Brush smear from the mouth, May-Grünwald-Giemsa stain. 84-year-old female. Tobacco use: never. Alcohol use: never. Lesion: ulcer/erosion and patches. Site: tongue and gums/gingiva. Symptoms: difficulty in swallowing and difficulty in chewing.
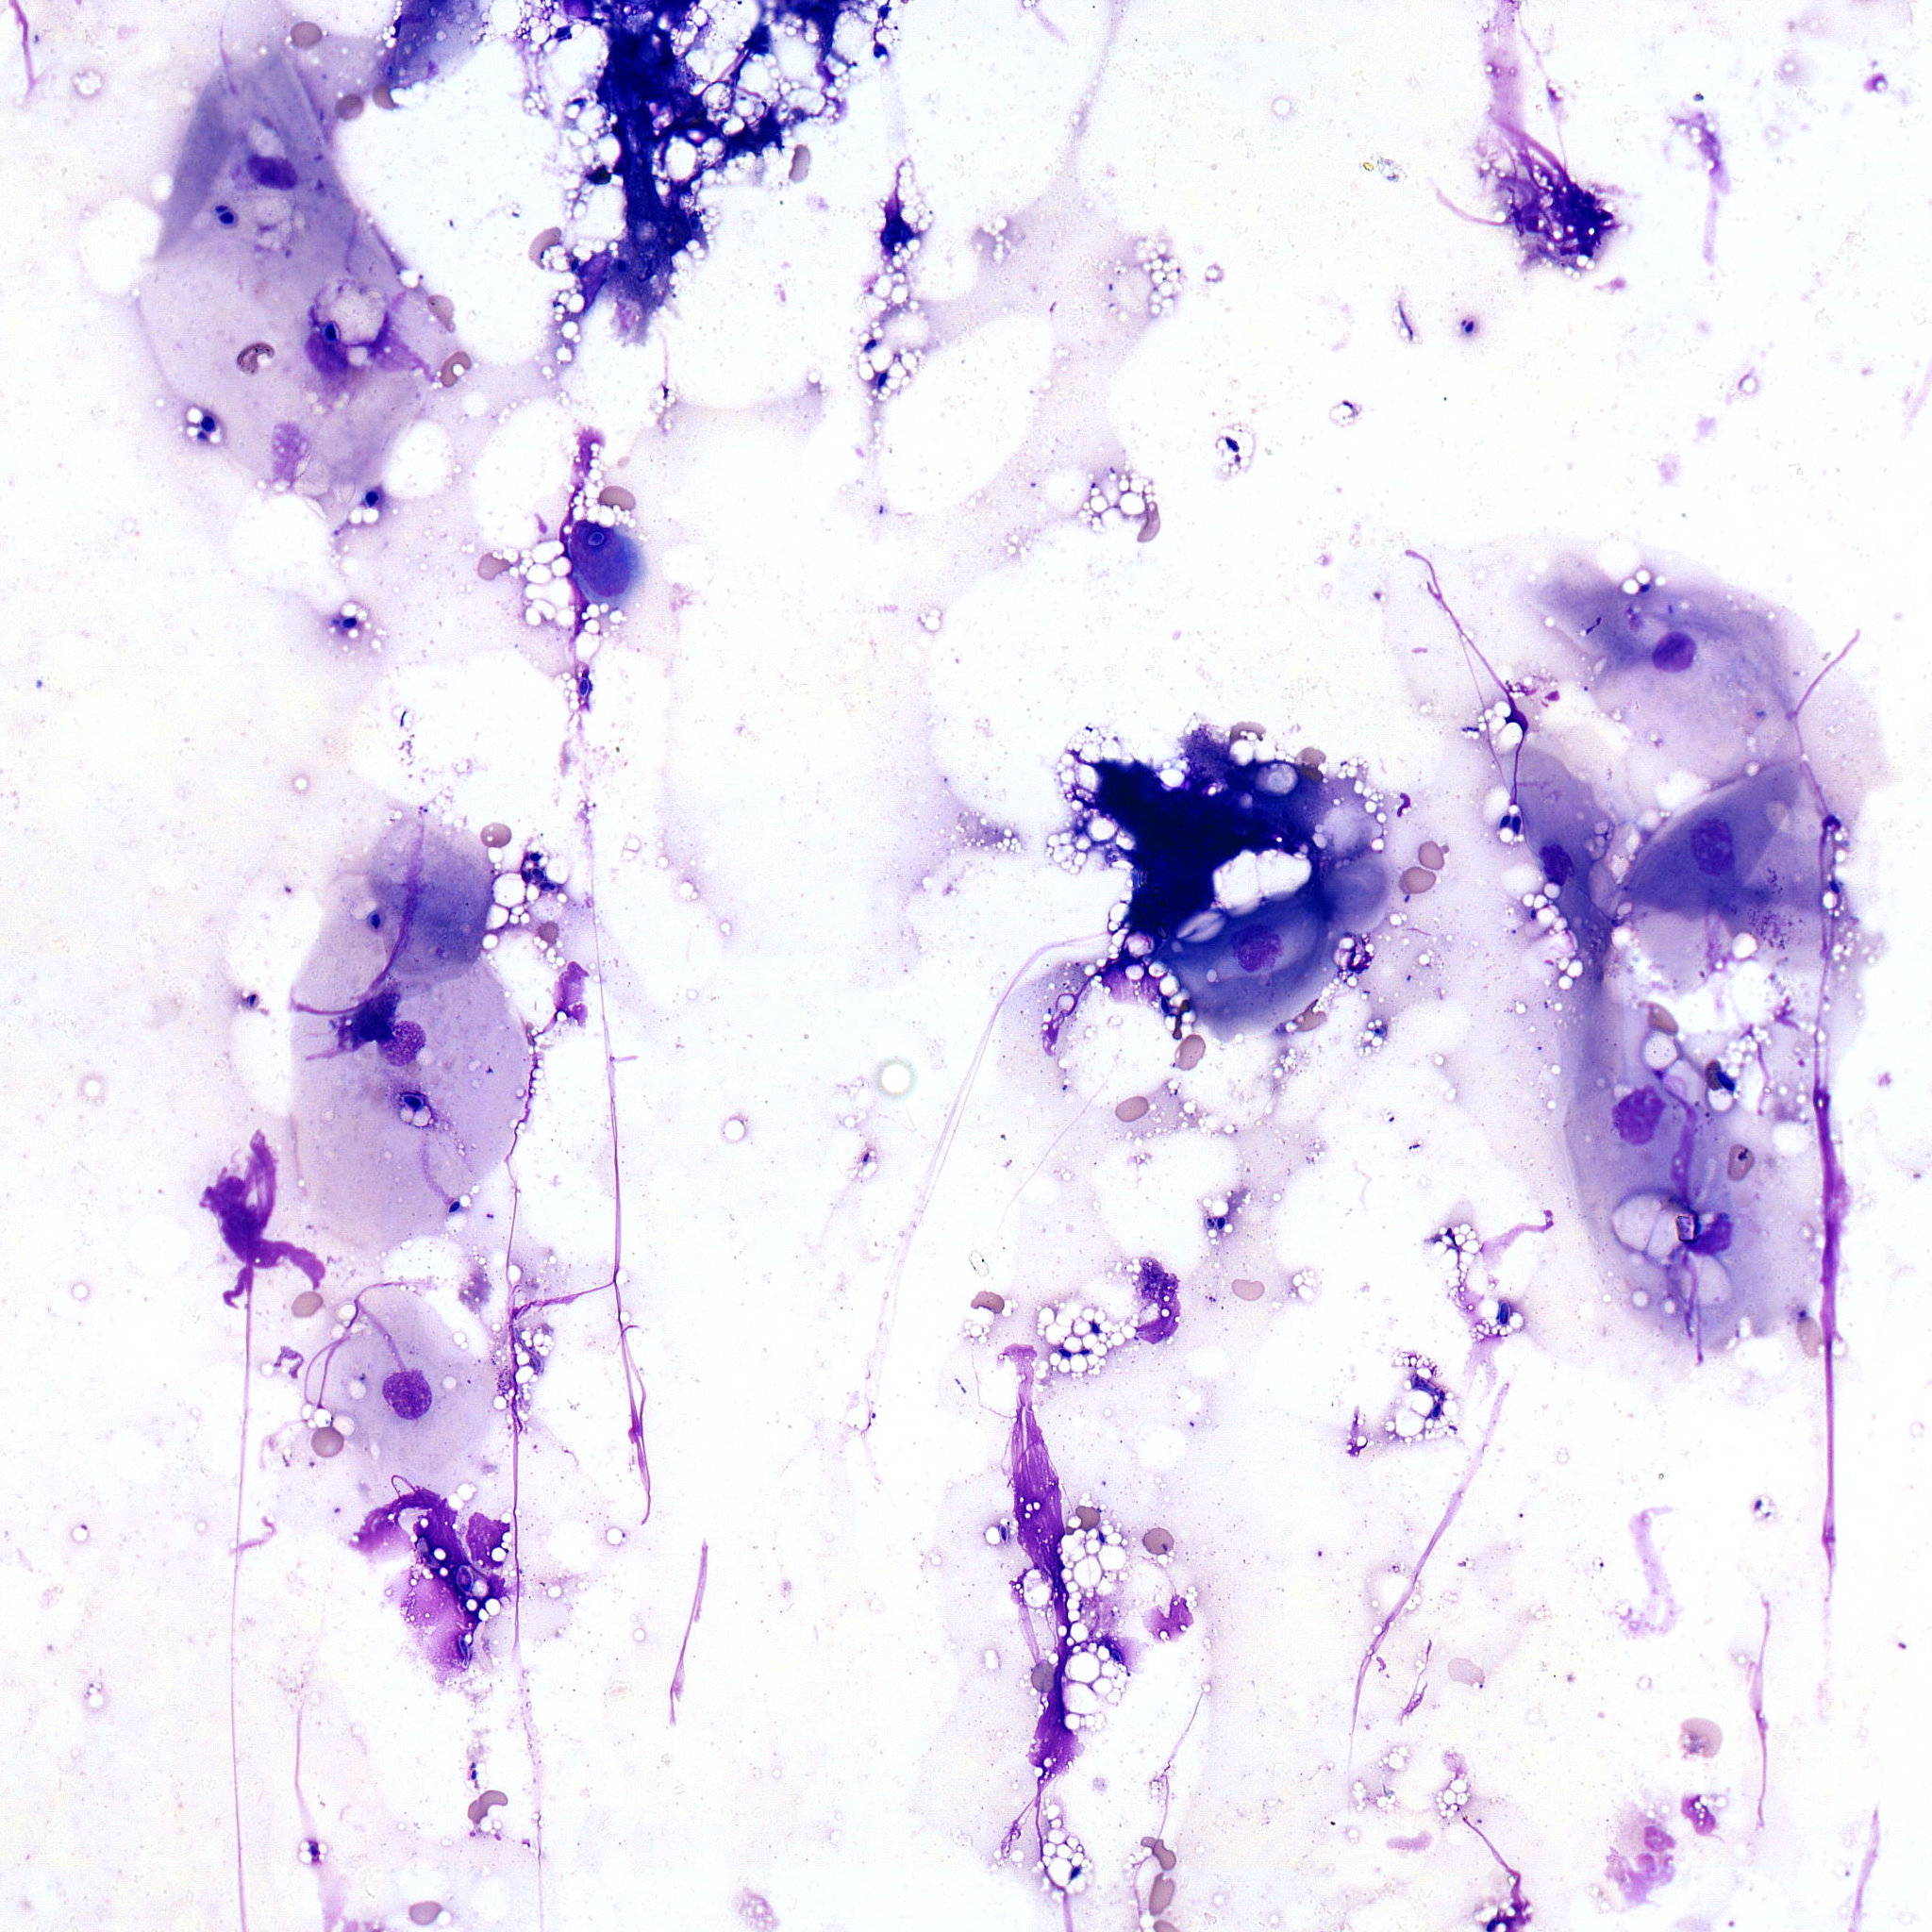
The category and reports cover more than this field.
Cytological category of the sample: II or III of IV, mild changes up to atypical or suspicious cells, not definitely malignant.
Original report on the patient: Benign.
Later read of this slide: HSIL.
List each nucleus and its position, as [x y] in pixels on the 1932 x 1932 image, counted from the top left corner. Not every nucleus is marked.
Nuclei: [271 172]; [326 354]; [601 560]; [1674 651]; [1712 847]; [1557 864]; [1258 949]; [403 1043]; [1639 1116]; [1708 1234]; [407 1394]